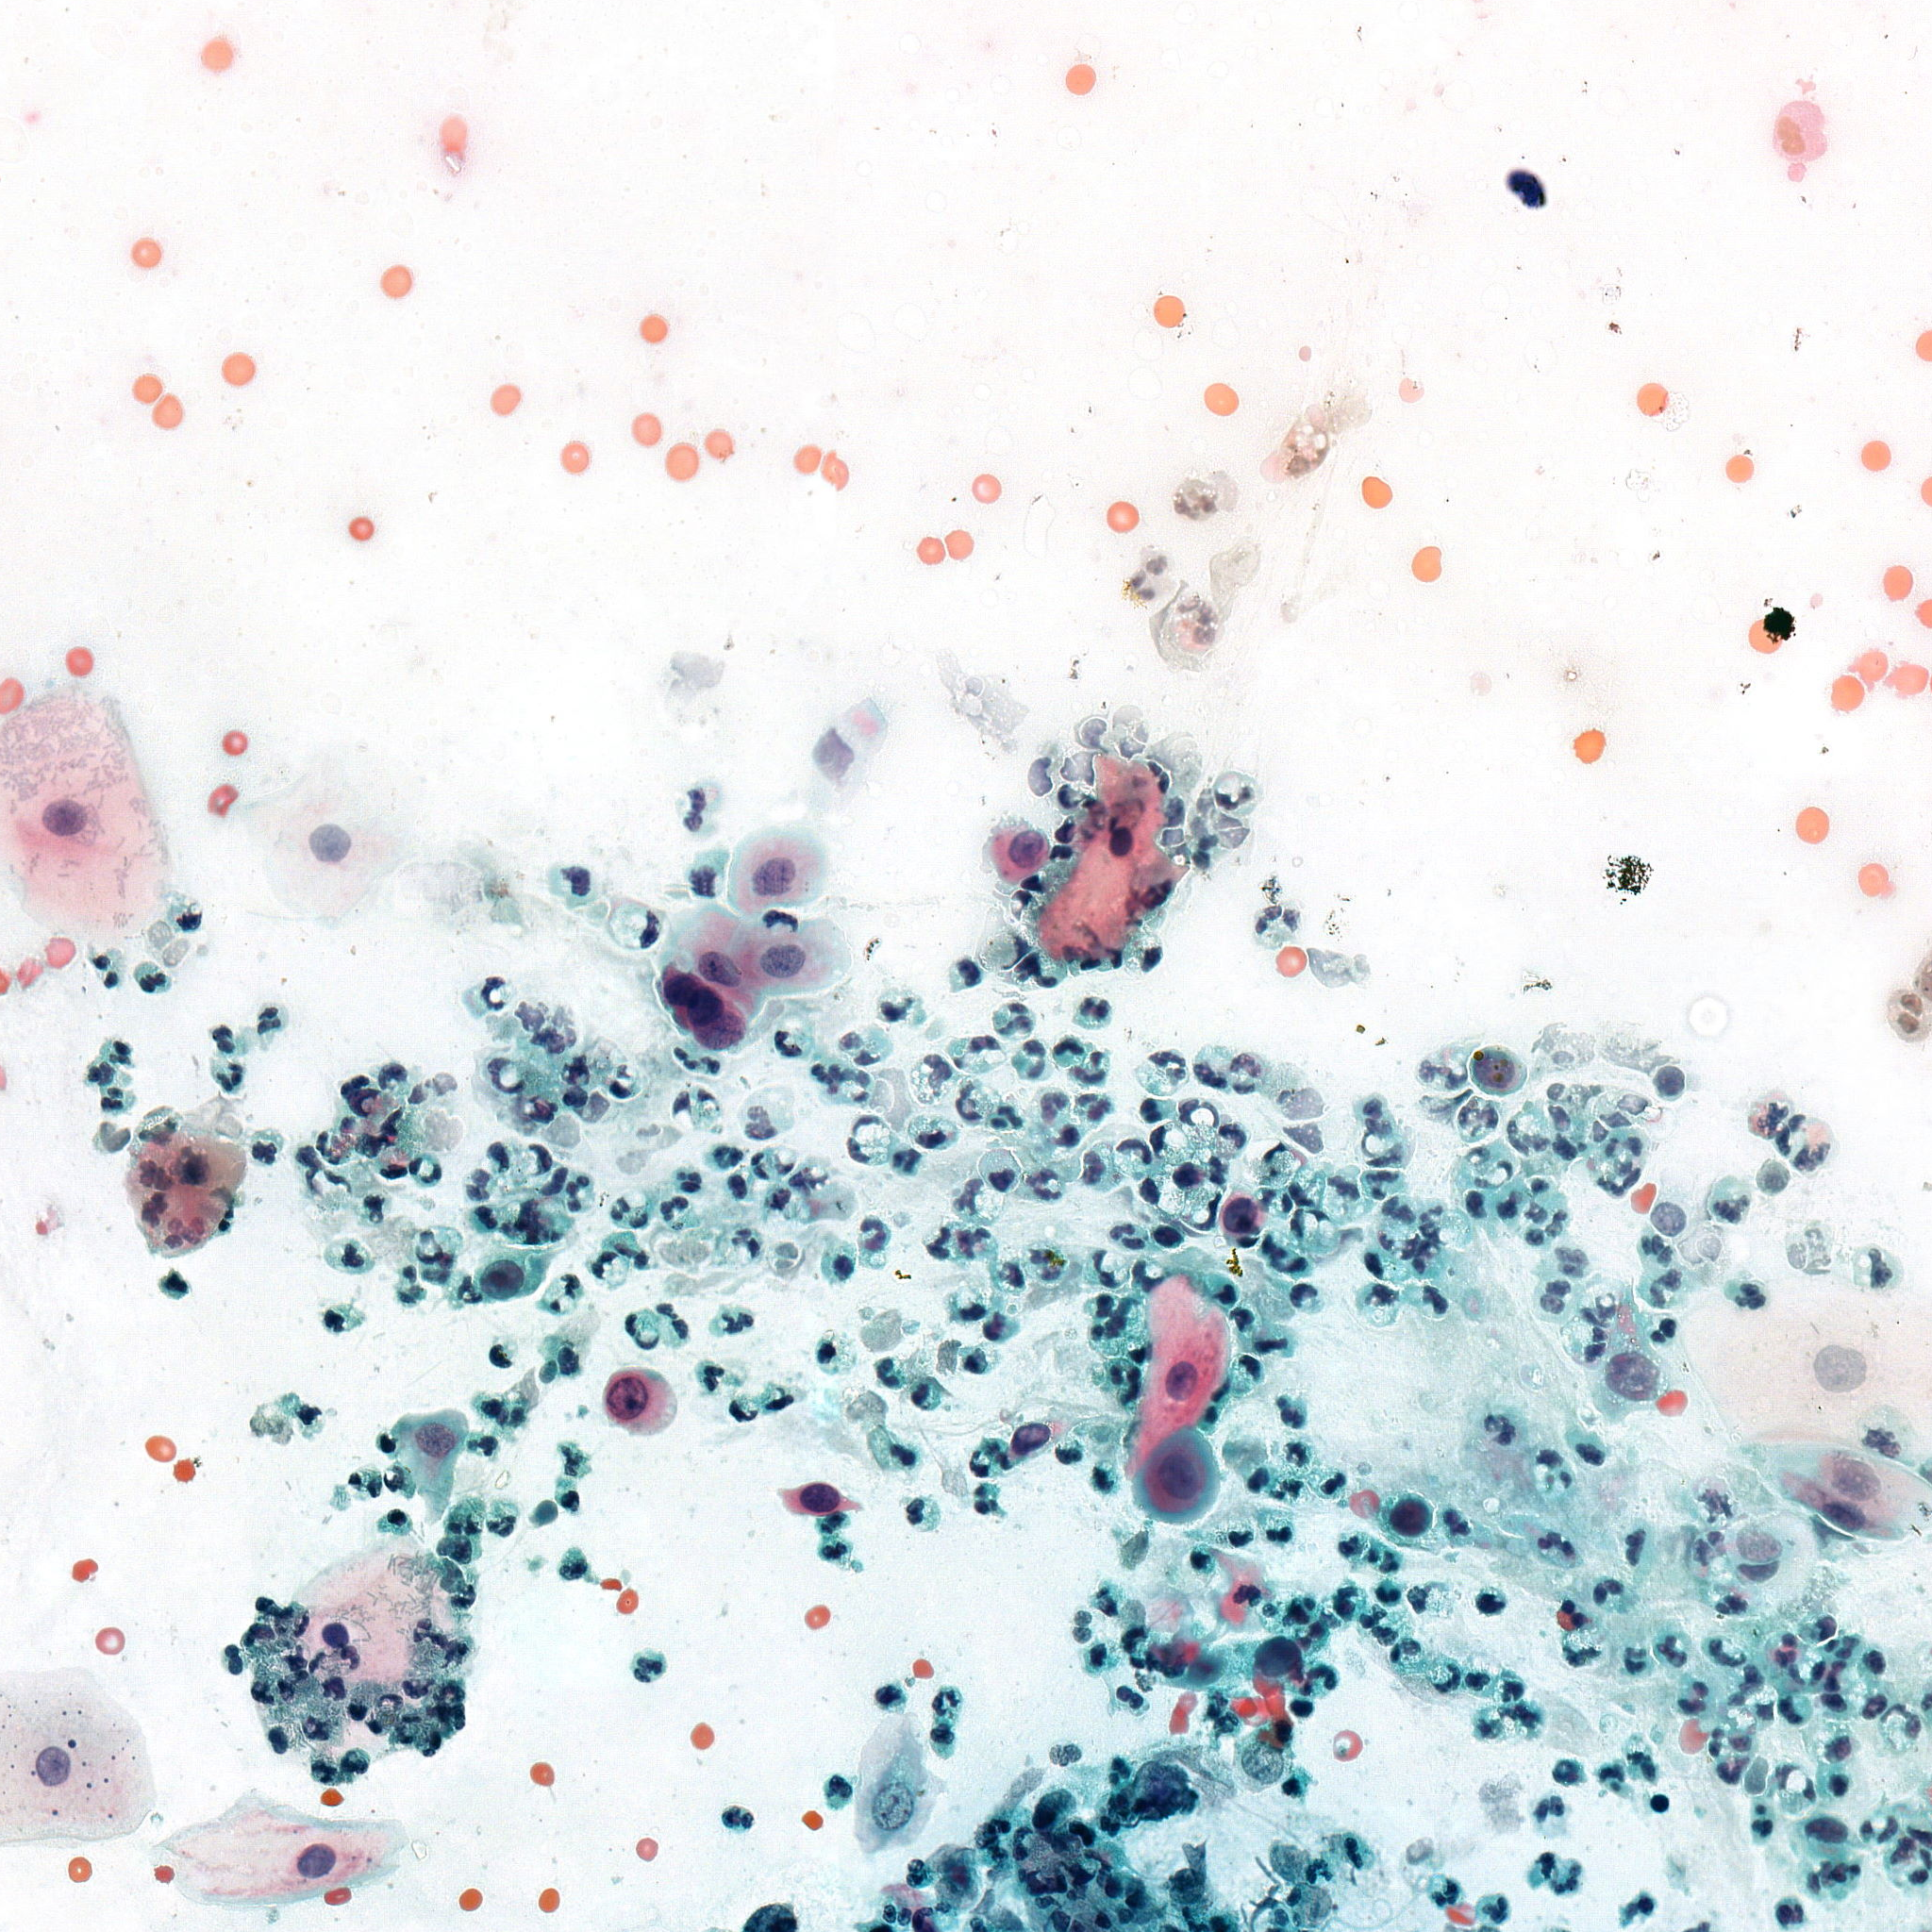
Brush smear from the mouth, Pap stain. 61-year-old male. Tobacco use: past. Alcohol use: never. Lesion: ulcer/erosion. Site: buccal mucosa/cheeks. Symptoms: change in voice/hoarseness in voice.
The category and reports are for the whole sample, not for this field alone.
The sample was graded category II or III on a scale from I to IV: changes from mild to suspicious, short of a definite malignant diagnosis.
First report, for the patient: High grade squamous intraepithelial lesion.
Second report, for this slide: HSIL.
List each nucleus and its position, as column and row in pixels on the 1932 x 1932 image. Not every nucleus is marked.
Nuclei: column 65, row 819; column 328, row 842; column 1120, row 842; column 1028, row 848; column 773, row 877; column 784, row 960; column 719, row 968; column 682, row 990; column 707, row 1007; column 721, row 1032; column 195, row 1169; column 1773, row 1177; column 1240, row 1215; column 502, row 1279; column 1633, row 1375; column 1181, row 1381; column 627, row 1399; column 435, row 1439; column 1178, row 1476; column 1856, row 1481; column 821, row 1498; column 1844, row 1515; column 1410, row 1519; column 53, row 1767; column 316, row 1862